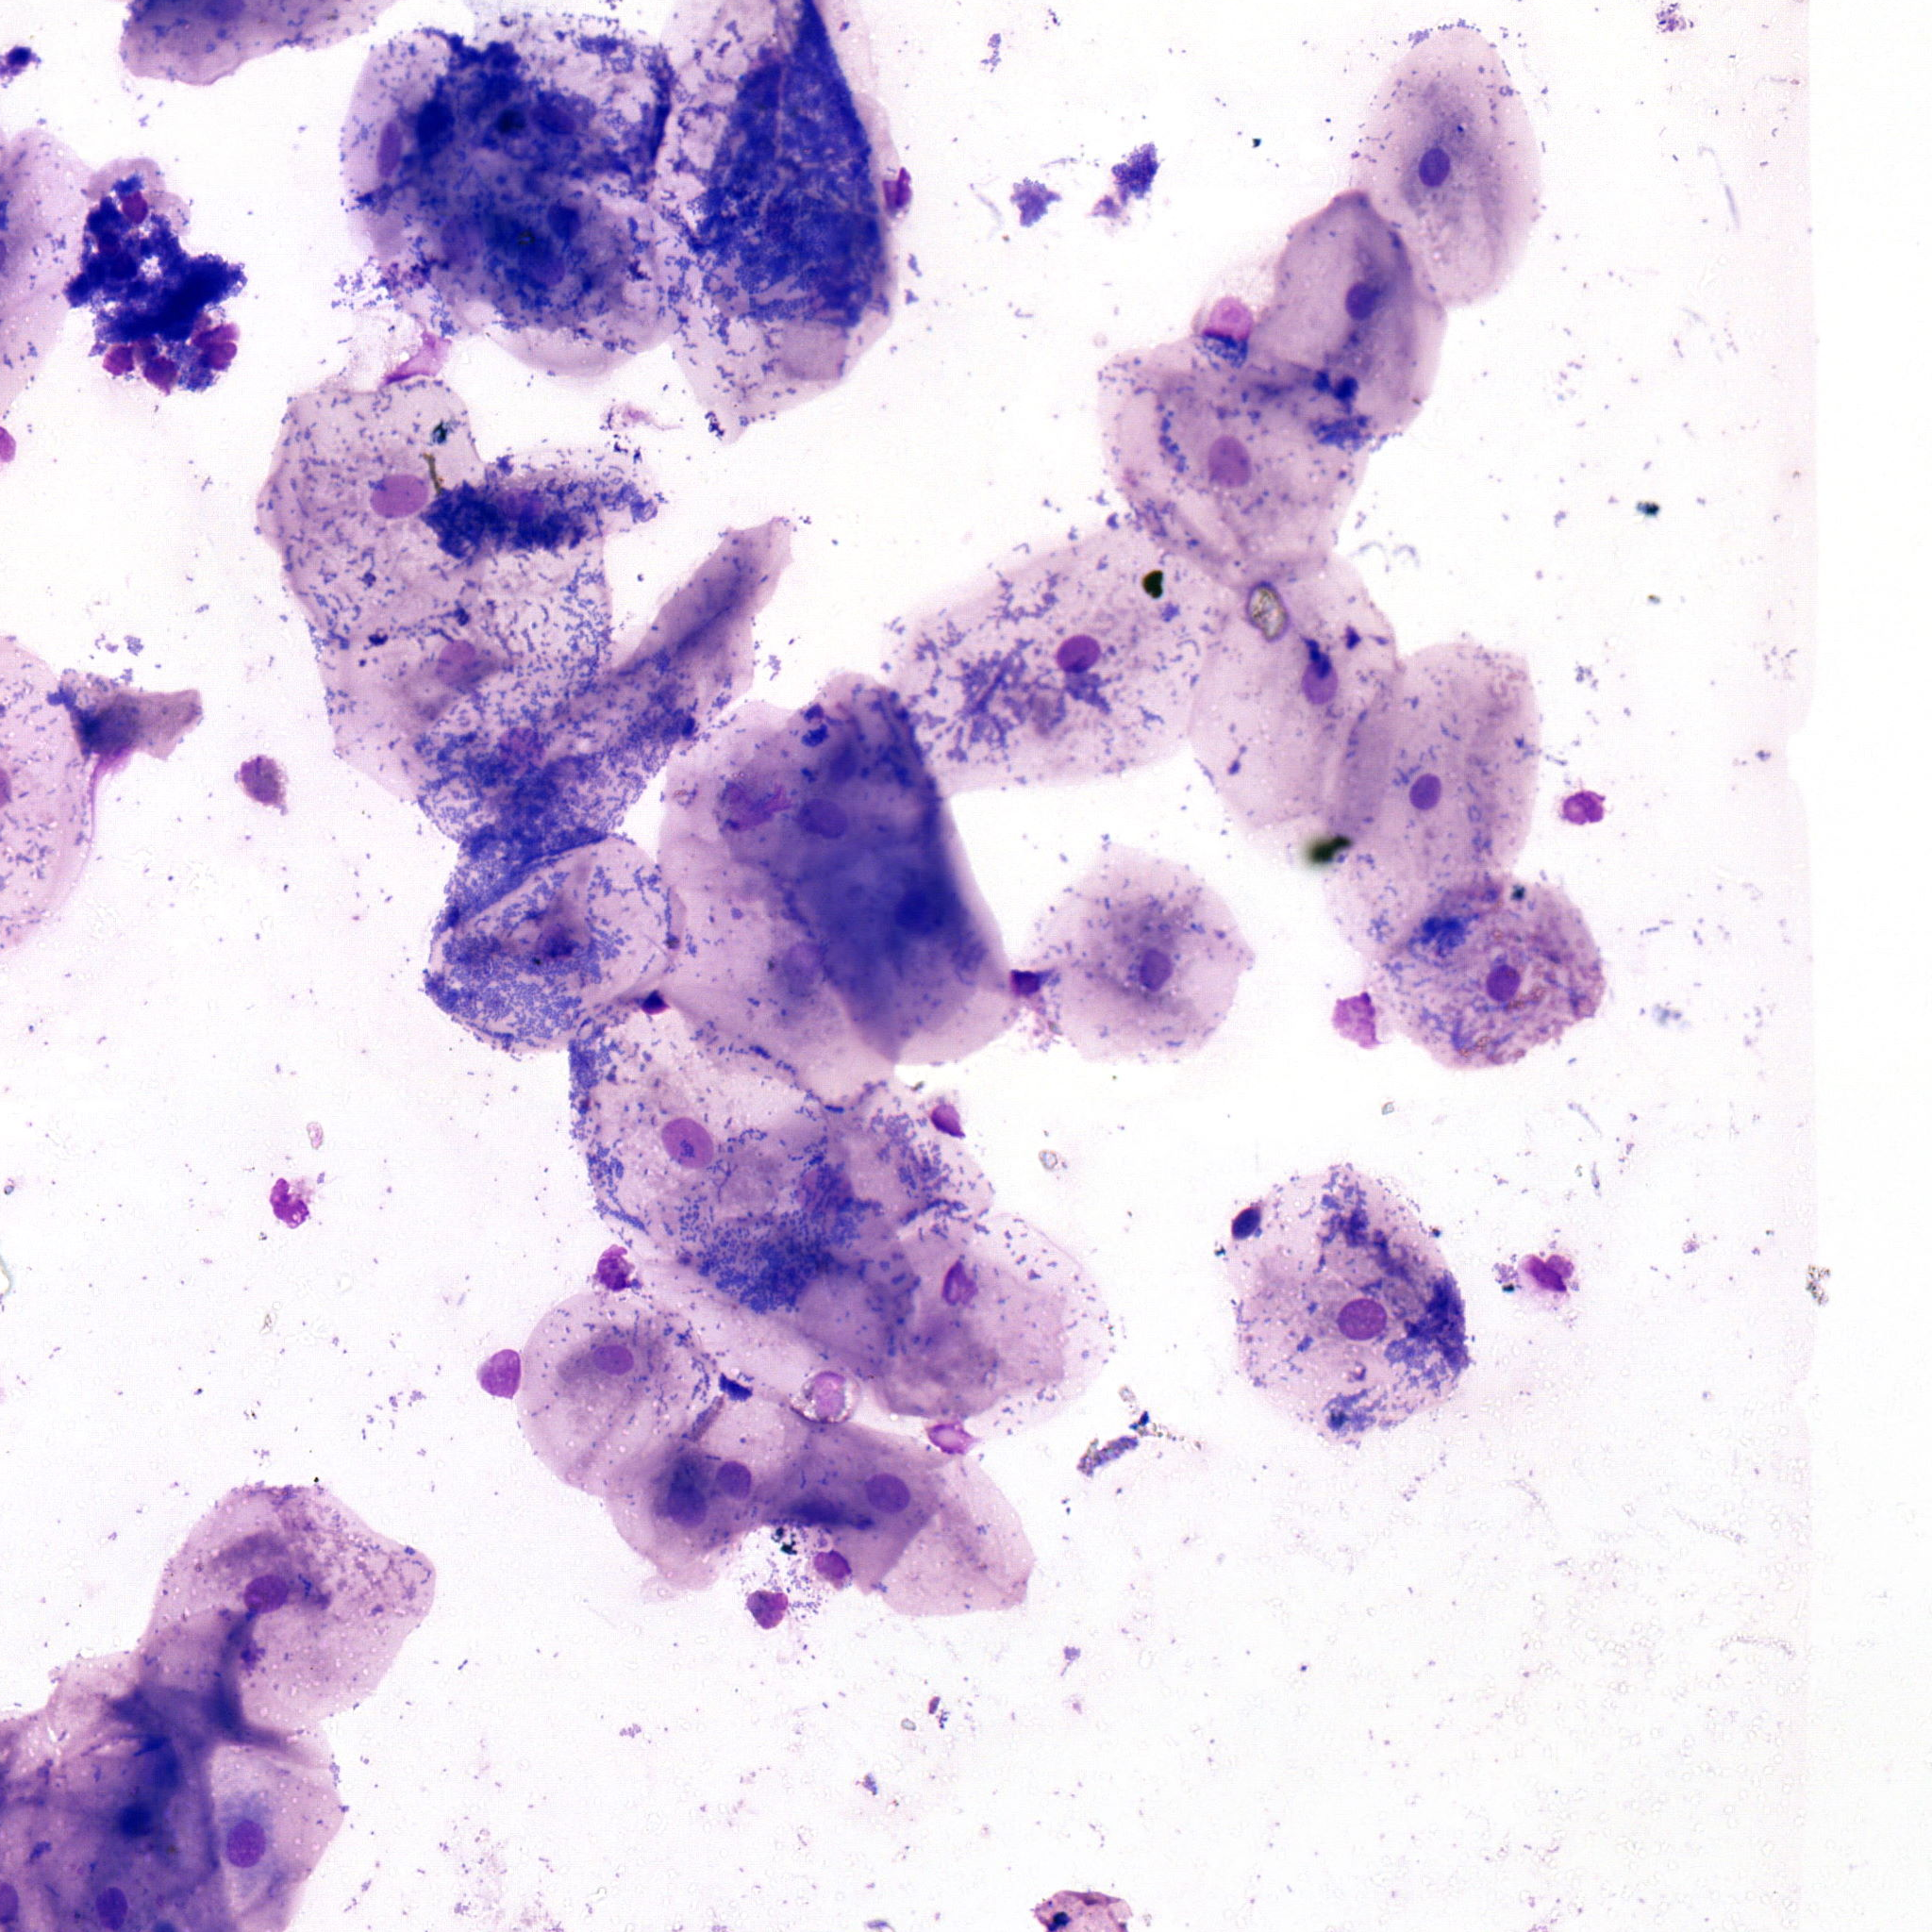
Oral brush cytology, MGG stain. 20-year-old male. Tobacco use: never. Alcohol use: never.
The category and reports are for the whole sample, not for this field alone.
Sample category I (scale I to IV): benign squamous cells without atypia.
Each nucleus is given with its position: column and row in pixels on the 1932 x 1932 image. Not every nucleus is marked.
Nuclei: column 390, row 146; column 1432, row 166; column 1362, row 300; column 1231, row 317; column 1227, row 459; column 399, row 496; column 1076, row 653; column 454, row 660; column 1319, row 681; column 1424, row 791; column 822, row 819; column 1155, row 969; column 1502, row 982; column 687, row 1143; column 823, row 1190; column 959, row 1283; column 1363, row 1319; column 613, row 1360; column 733, row 1479; column 886, row 1492; column 686, row 1505; column 266, row 1593; column 246, row 1843; column 111, row 1909
Original report on the patient: Normal.
Later read of this slide: Inflammation.